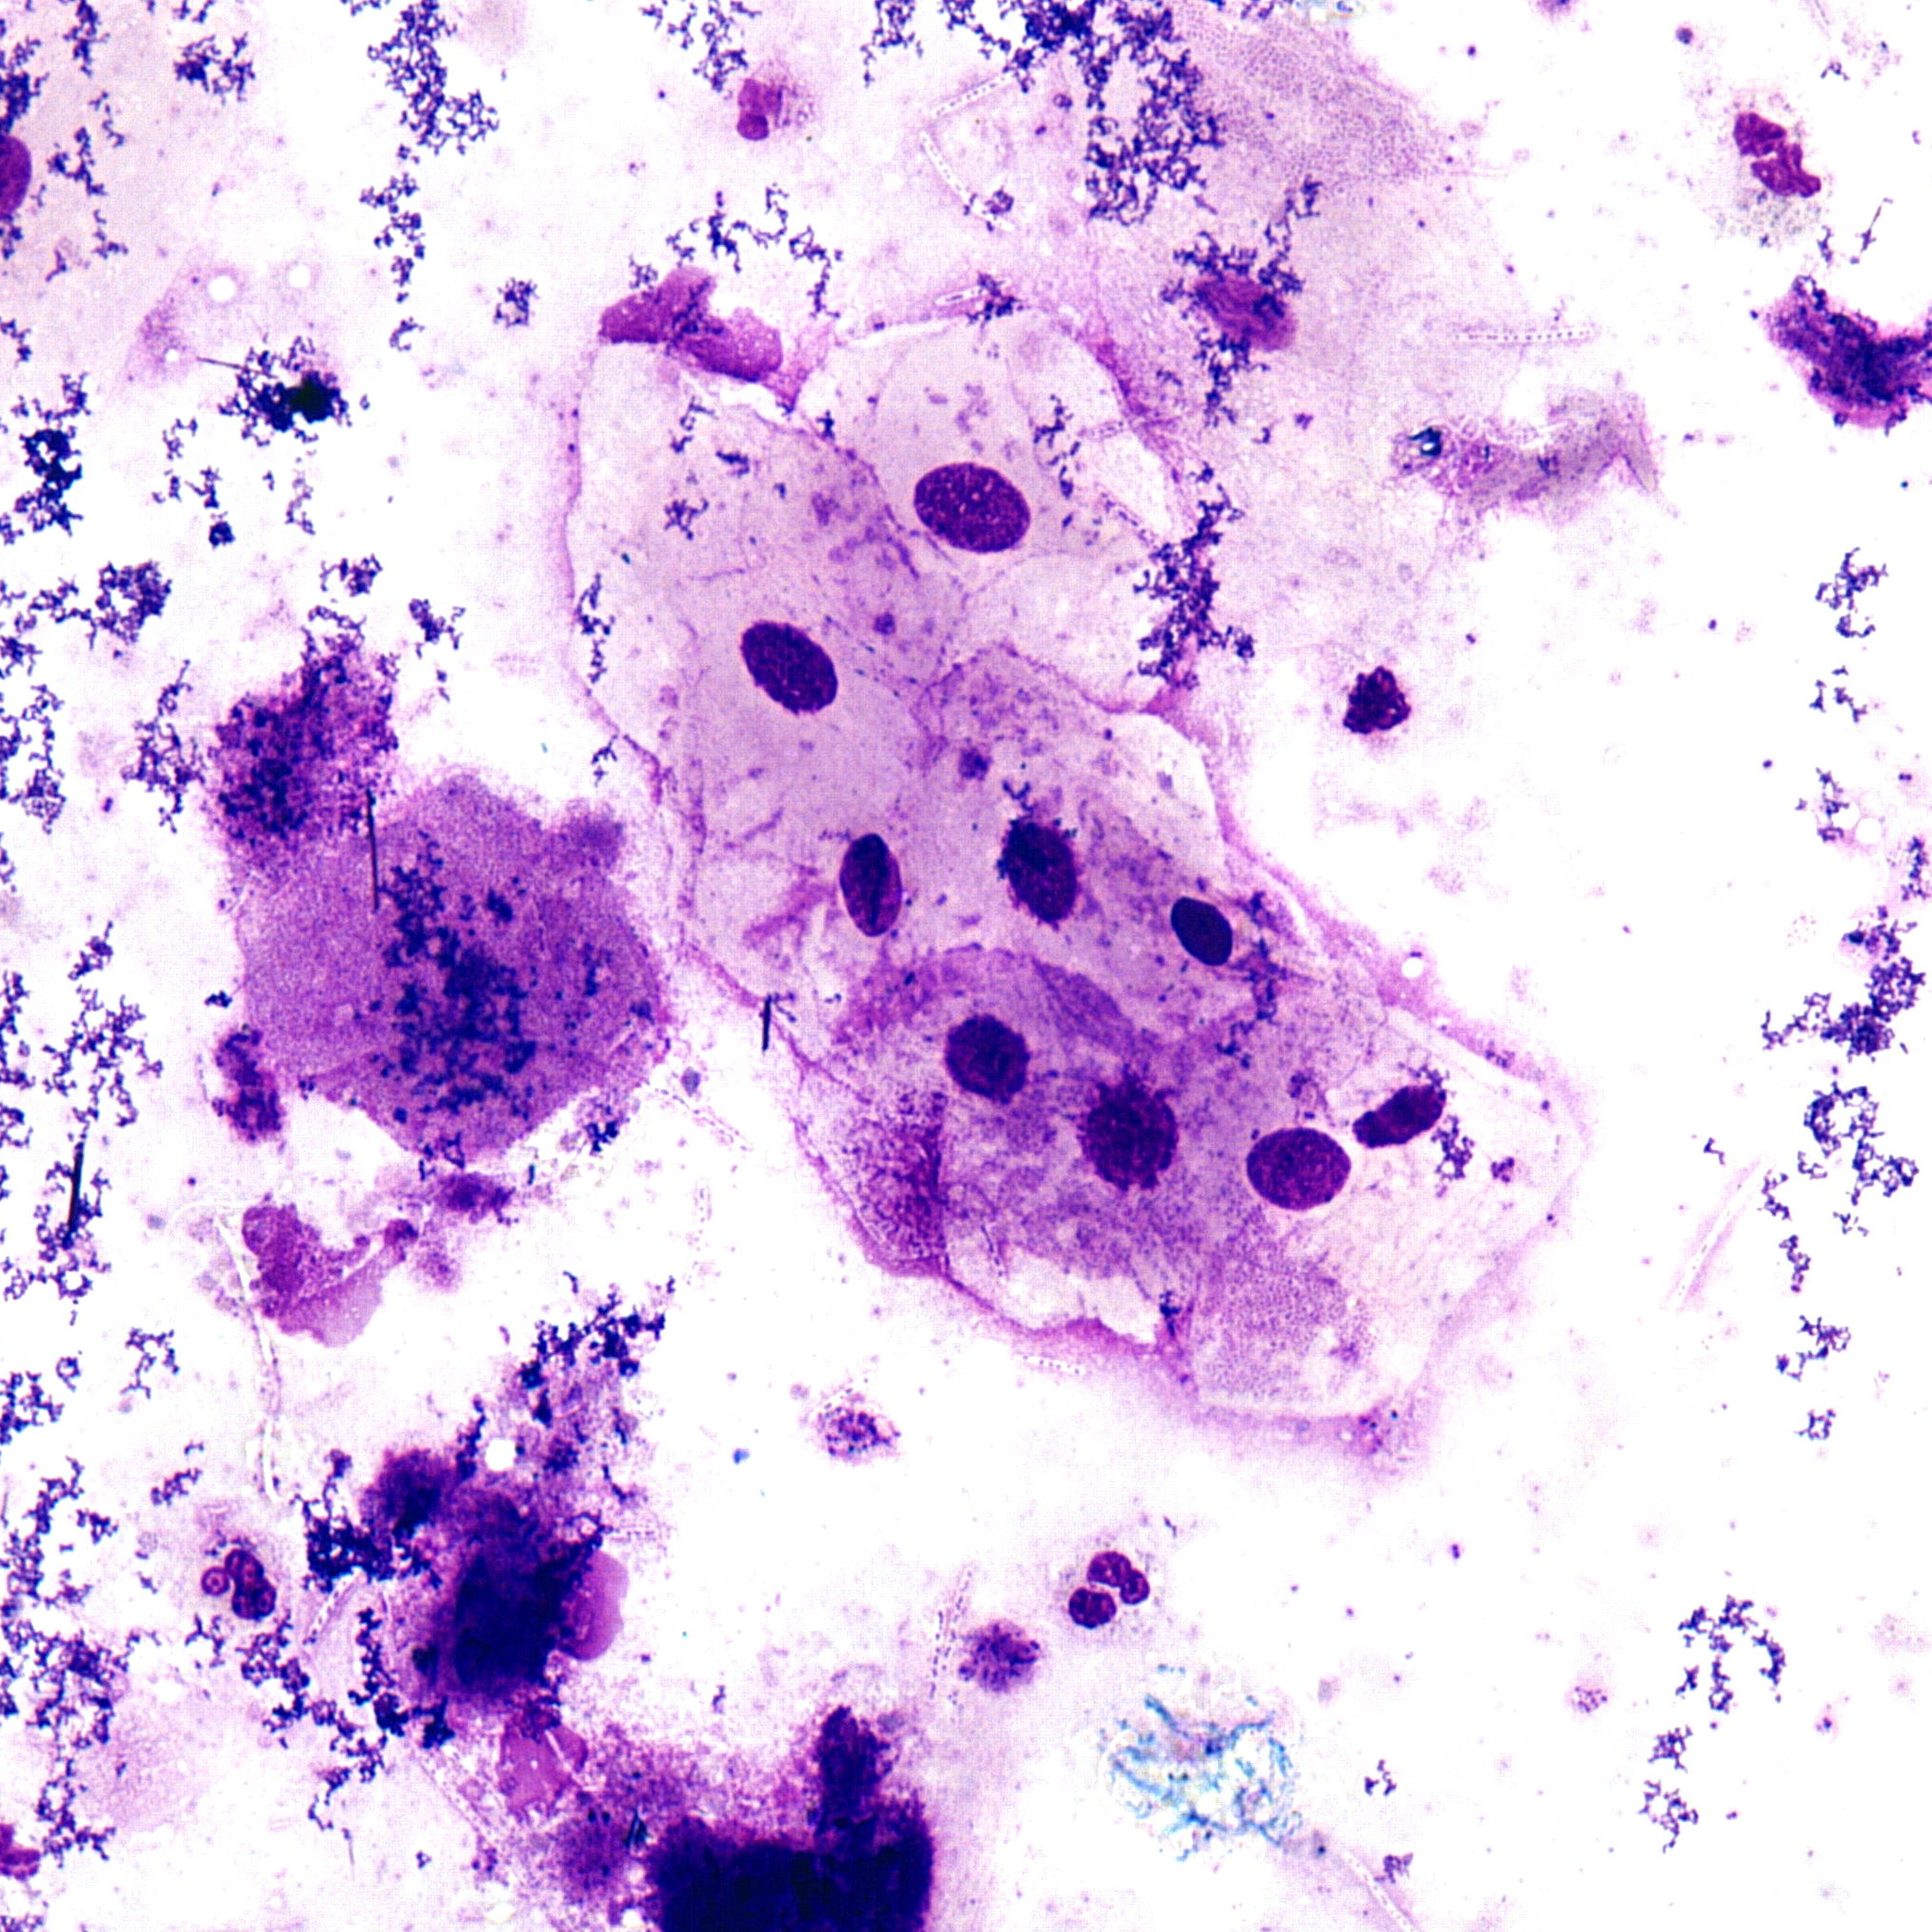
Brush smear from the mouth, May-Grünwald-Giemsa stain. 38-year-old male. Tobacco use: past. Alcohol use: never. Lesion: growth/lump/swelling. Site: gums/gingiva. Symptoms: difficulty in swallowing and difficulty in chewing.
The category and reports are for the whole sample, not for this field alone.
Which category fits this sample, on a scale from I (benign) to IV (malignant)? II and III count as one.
Category II or III: mild changes up to atypical or suspicious cells, not definitely malignant.
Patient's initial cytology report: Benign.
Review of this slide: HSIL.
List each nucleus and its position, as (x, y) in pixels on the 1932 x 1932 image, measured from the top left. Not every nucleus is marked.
Nuclei: (972, 507); (789, 667); (1038, 870); (870, 884); (1201, 931); (987, 1058); (1127, 1132); (1299, 1169)